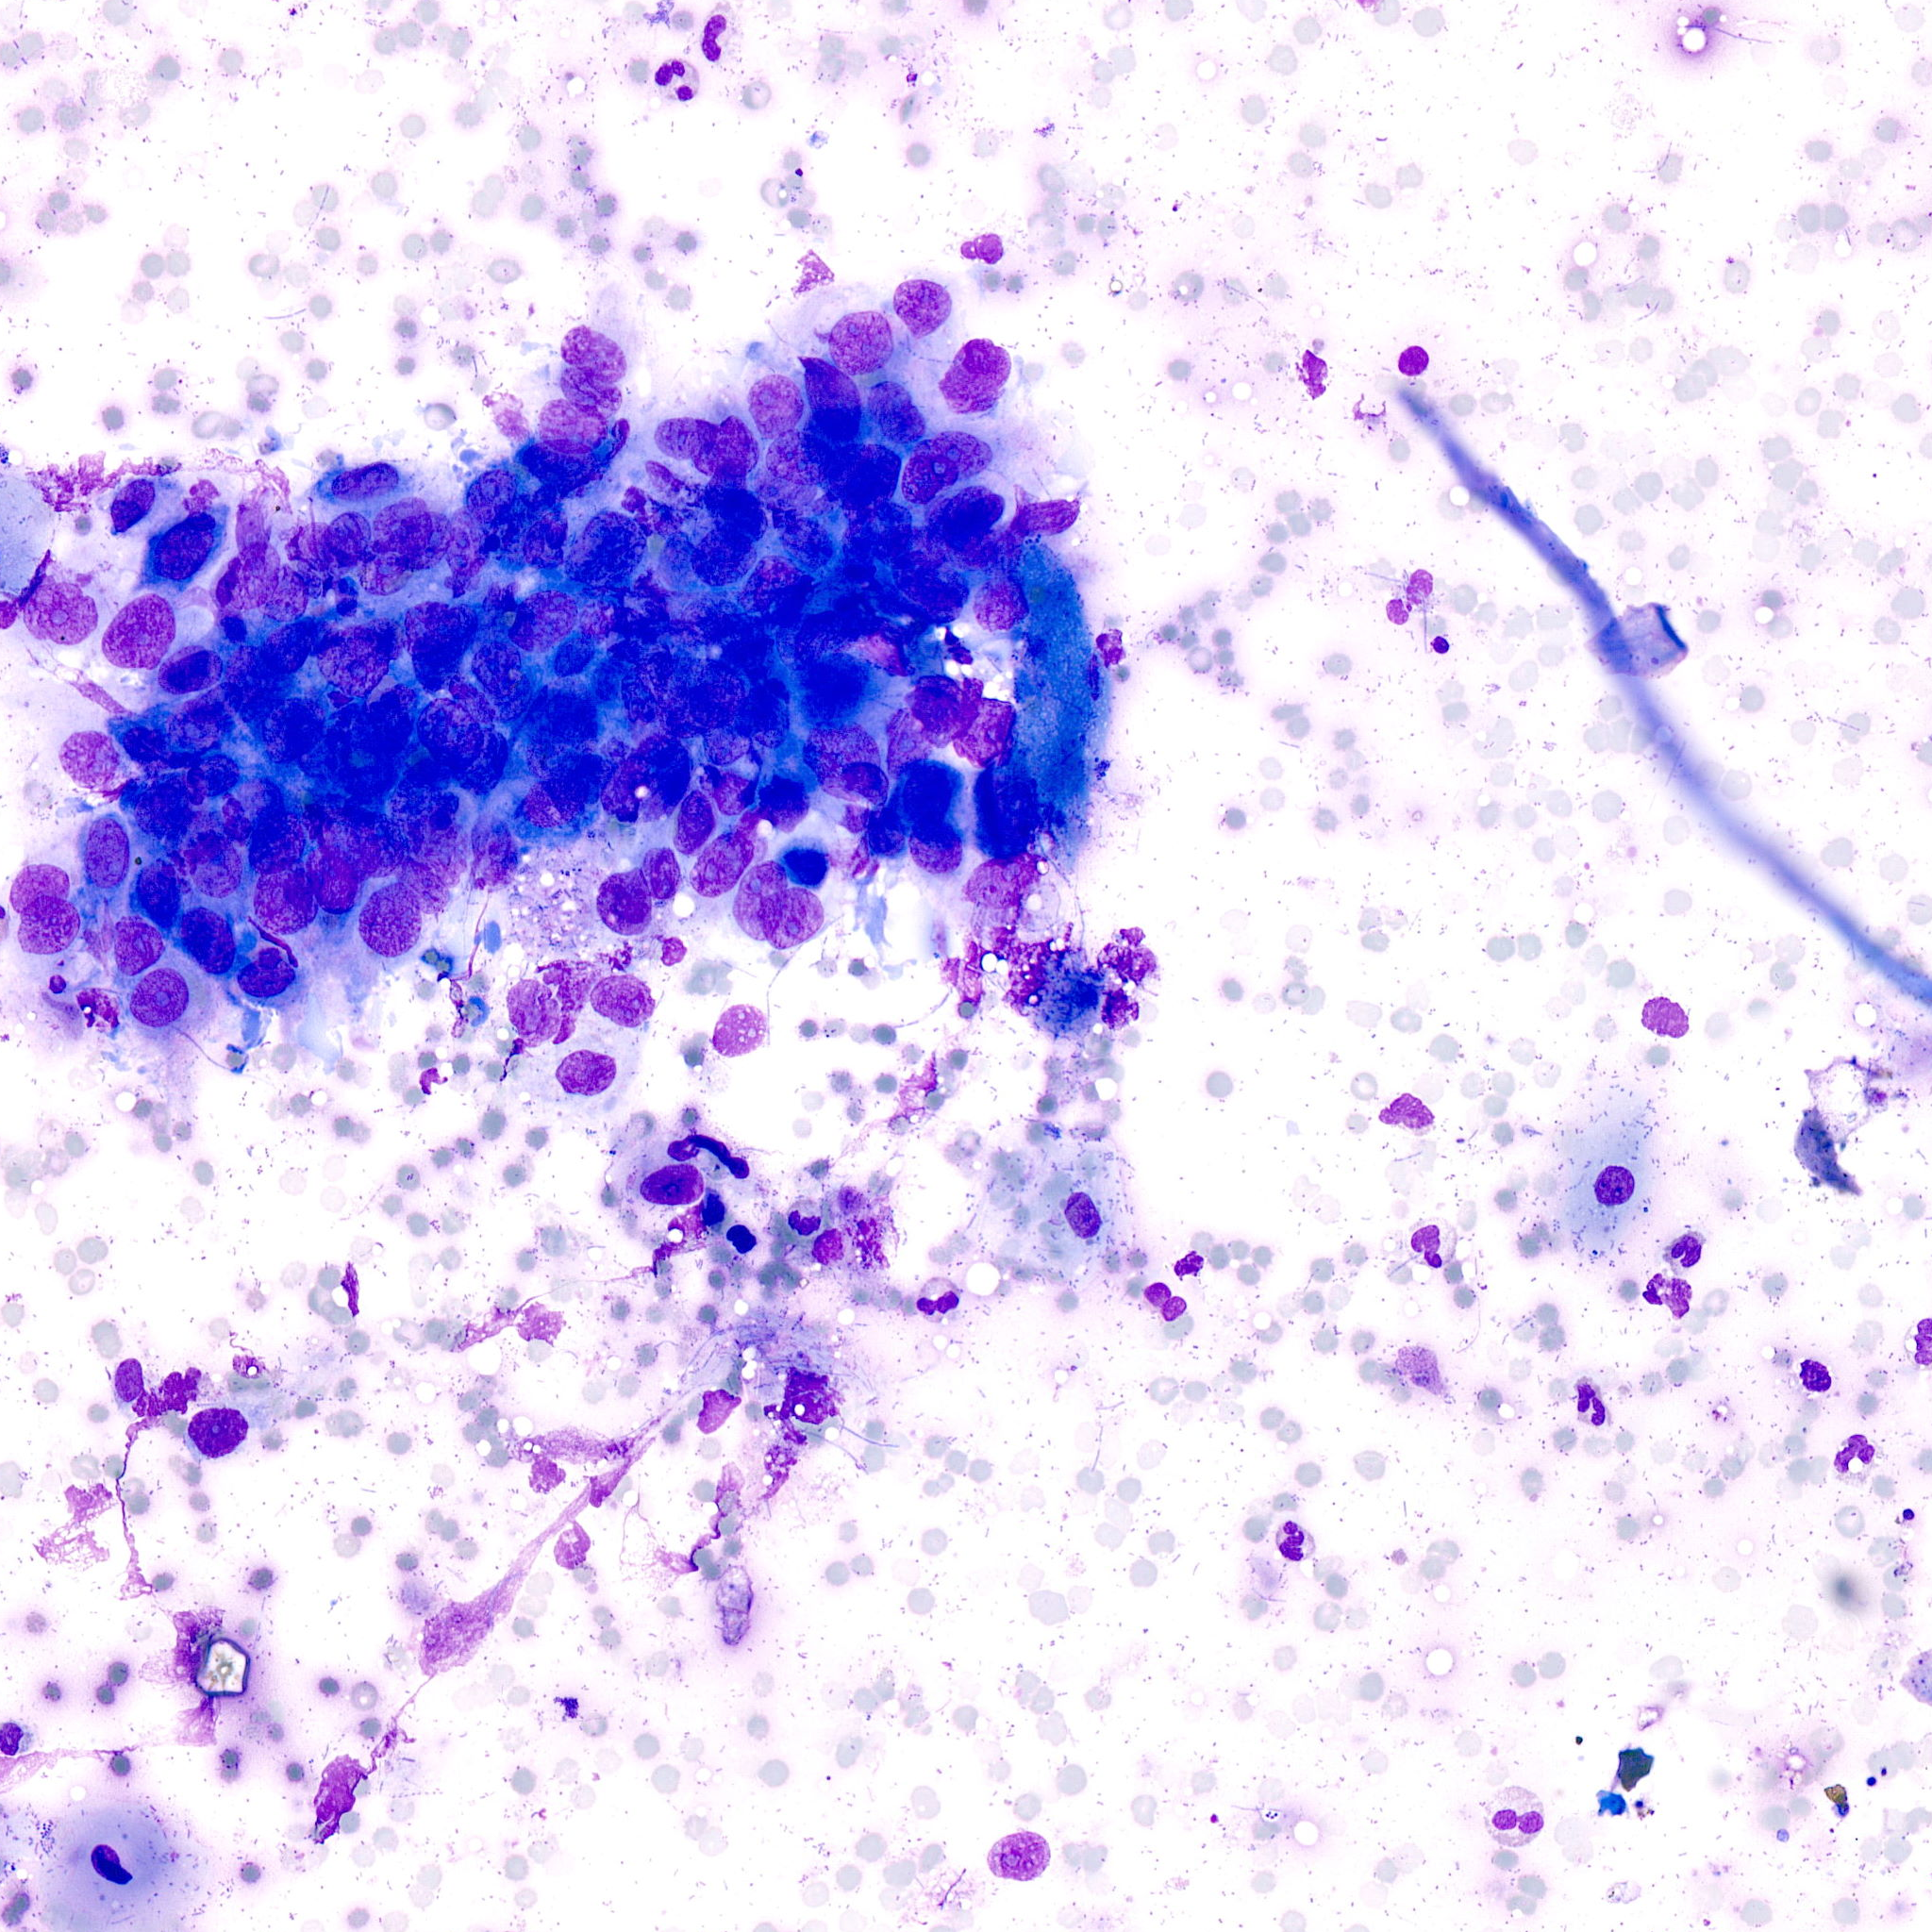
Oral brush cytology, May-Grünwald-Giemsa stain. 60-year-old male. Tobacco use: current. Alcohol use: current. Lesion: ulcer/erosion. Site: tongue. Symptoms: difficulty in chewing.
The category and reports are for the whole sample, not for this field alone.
The sample was graded category II or III on a scale from I to IV: changes from mild to suspicious, short of a definite malignant diagnosis.
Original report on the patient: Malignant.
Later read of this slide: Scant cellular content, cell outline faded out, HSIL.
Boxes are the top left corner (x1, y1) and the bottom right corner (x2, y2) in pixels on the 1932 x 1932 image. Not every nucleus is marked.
Nuclei: x1=794, y1=356, x2=859, y2=440; x1=522, y1=444, x2=595, y2=486; x1=837, y1=445, x2=899, y2=508; x1=332, y1=462, x2=399, y2=501; x1=469, y1=468, x2=517, y2=522; x1=706, y1=485, x2=768, y2=542; x1=944, y1=487, x2=1005, y2=549; x1=375, y1=497, x2=431, y2=555; x1=324, y1=512, x2=369, y2=564; x1=524, y1=512, x2=567, y2=567; x1=783, y1=519, x2=832, y2=570; x1=568, y1=510, x2=645, y2=585; x1=445, y1=507, x2=483, y2=596; x1=691, y1=533, x2=757, y2=586; x1=362, y1=546, x2=411, y2=593; x1=235, y1=542, x2=282, y2=612; x1=511, y1=592, x2=575, y2=652; x1=263, y1=625, x2=314, y2=673; x1=552, y1=635, x2=594, y2=676; x1=317, y1=621, x2=399, y2=693; x1=413, y1=630, x2=459, y2=691; x1=473, y1=643, x2=520, y2=694; x1=165, y1=651, x2=223, y2=691; x1=802, y1=658, x2=862, y2=722; x1=691, y1=677, x2=742, y2=727; x1=908, y1=675, x2=976, y2=746; x1=269, y1=699, x2=327, y2=759; x1=958, y1=700, x2=1015, y2=766; x1=421, y1=700, x2=481, y2=770; x1=604, y1=735, x2=689, y2=824; x1=843, y1=762, x2=890, y2=808; x1=714, y1=773, x2=753, y2=816; x1=523, y1=783, x2=582, y2=825; x1=140, y1=778, x2=187, y2=836; x1=674, y1=791, x2=712, y2=853; x1=252, y1=808, x2=305, y2=872; x1=473, y1=818, x2=515, y2=888; x1=85, y1=820, x2=130, y2=889; x1=691, y1=832, x2=750, y2=896; x1=188, y1=833, x2=240, y2=897; x1=650, y1=850, x2=680, y2=901; x1=308, y1=843, x2=356, y2=916; x1=399, y1=860, x2=447, y2=916; x1=136, y1=859, x2=176, y2=927; x1=256, y1=863, x2=318, y2=931; x1=598, y1=871, x2=651, y2=936; x1=361, y1=884, x2=419, y2=957; x1=179, y1=908, x2=236, y2=975; x1=118, y1=921, x2=163, y2=974; x1=236, y1=948, x2=296, y2=1000; x1=128, y1=968, x2=189, y2=1028